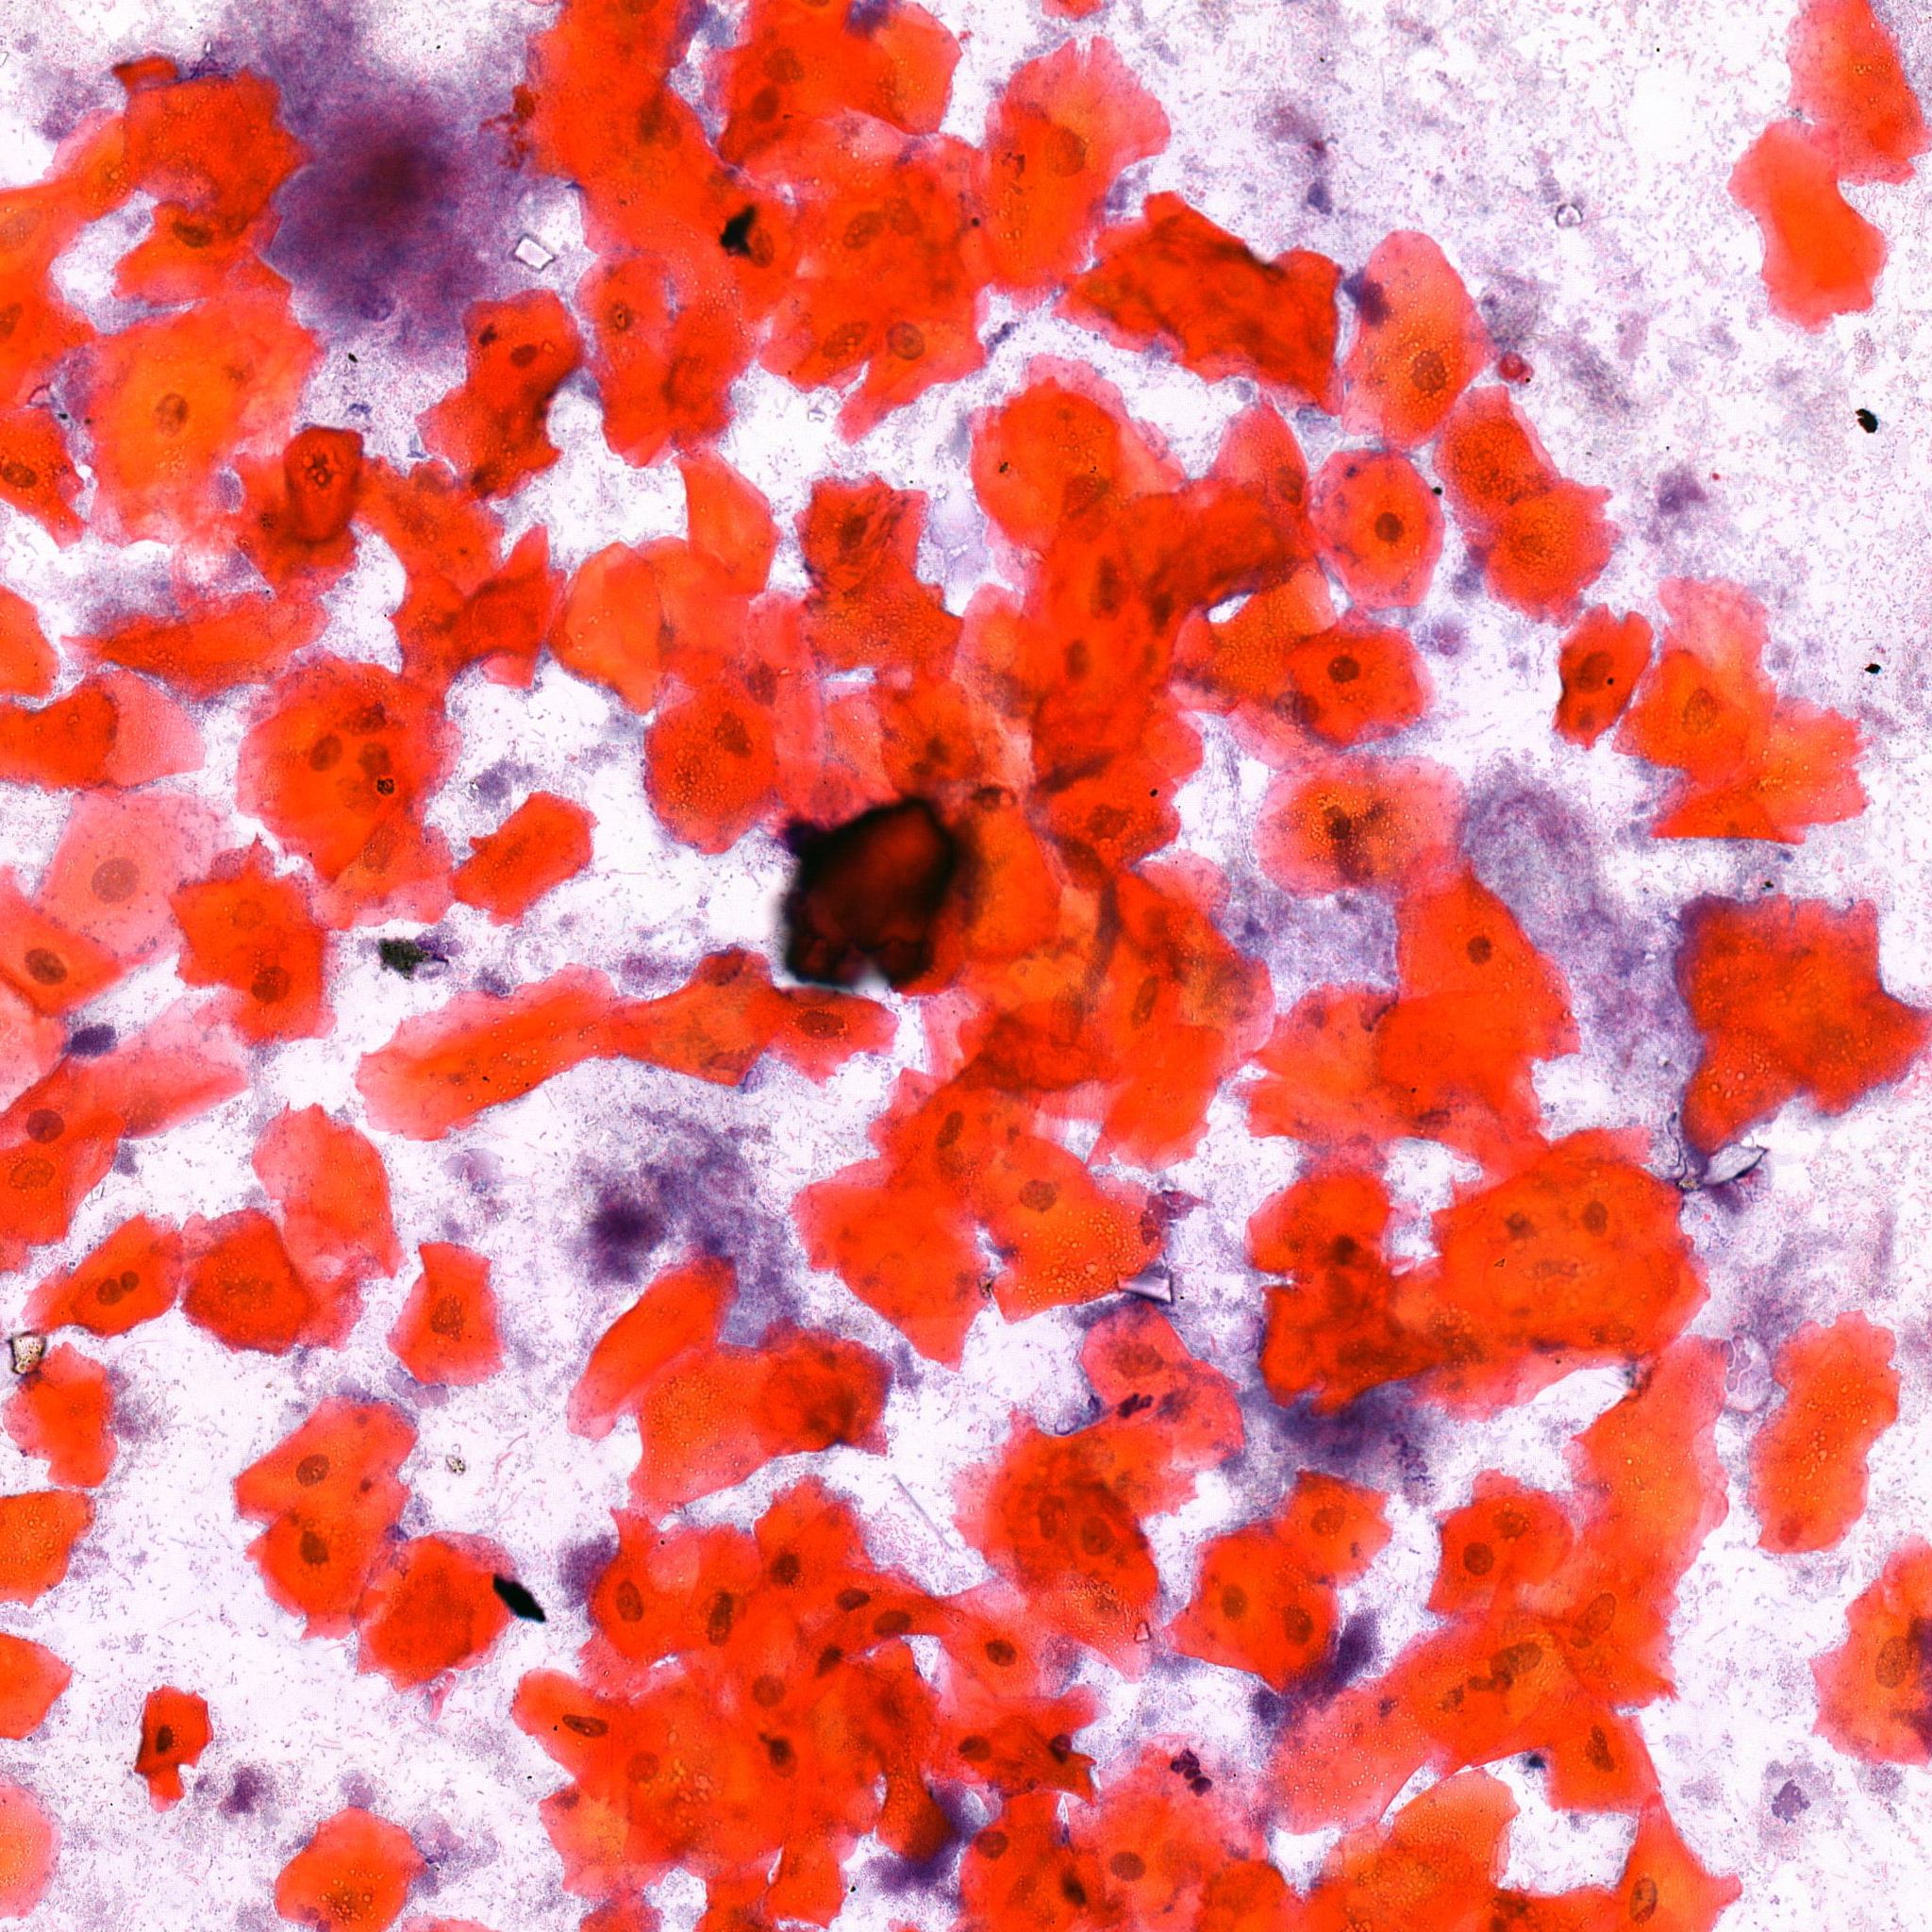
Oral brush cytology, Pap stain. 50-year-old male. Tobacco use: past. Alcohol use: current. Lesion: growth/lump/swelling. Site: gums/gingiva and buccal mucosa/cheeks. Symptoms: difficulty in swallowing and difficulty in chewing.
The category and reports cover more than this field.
Sample category I (scale I to IV): normal or benign squamous epithelial cells, no cytological atypia.
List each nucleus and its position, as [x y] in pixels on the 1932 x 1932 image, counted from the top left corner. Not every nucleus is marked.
Nuclei: [783 65]; [766 103]; [1065 153]; [903 217]; [865 231]; [193 233]; [762 247]; [12 321]; [846 339]; [905 340]; [524 355]; [1429 371]; [172 416]; [20 475]; [1291 486]; [1086 508]; [1389 528]; [853 531]; [1109 588]; [1078 661]; [1345 668]; [1595 672]; [763 685]; [1298 709]; [1699 712]; [364 720]; [735 735]; [326 755]; [377 761]; [358 795]; [1108 819]; [1338 822]; [381 849]; [117 880]; [247 914]; [1480 949]; [46 967]; [271 985]; [1145 1001]; [1066 1018]; [820 1025]; [45 1126]; [949 1127]; [31 1174]; [1037 1195]; [1596 1219]; [130 1282]; [111 1292]; [450 1316]; [1137 1360]; [314 1470]; [1056 1517]; [1329 1520]; [1510 1524]; [1789 1530]; [1097 1535]; [314 1547]; [1479 1558]; [629 1602]; [1236 1602]; [1592 1621]; [893 1624]; [1297 1624]; [1001 1653]; [1515 1658]; [1893 1661]; [768 1691]; [585 1726]; [164 1739]; [975 1749]; [643 1767]; [991 1843]; [1128 1867]; [1644 1900]
Patient's initial cytology report: Focal dense lymphocytic infiltrate with fibrosis.
Review of this slide: Normal, uneven smear.